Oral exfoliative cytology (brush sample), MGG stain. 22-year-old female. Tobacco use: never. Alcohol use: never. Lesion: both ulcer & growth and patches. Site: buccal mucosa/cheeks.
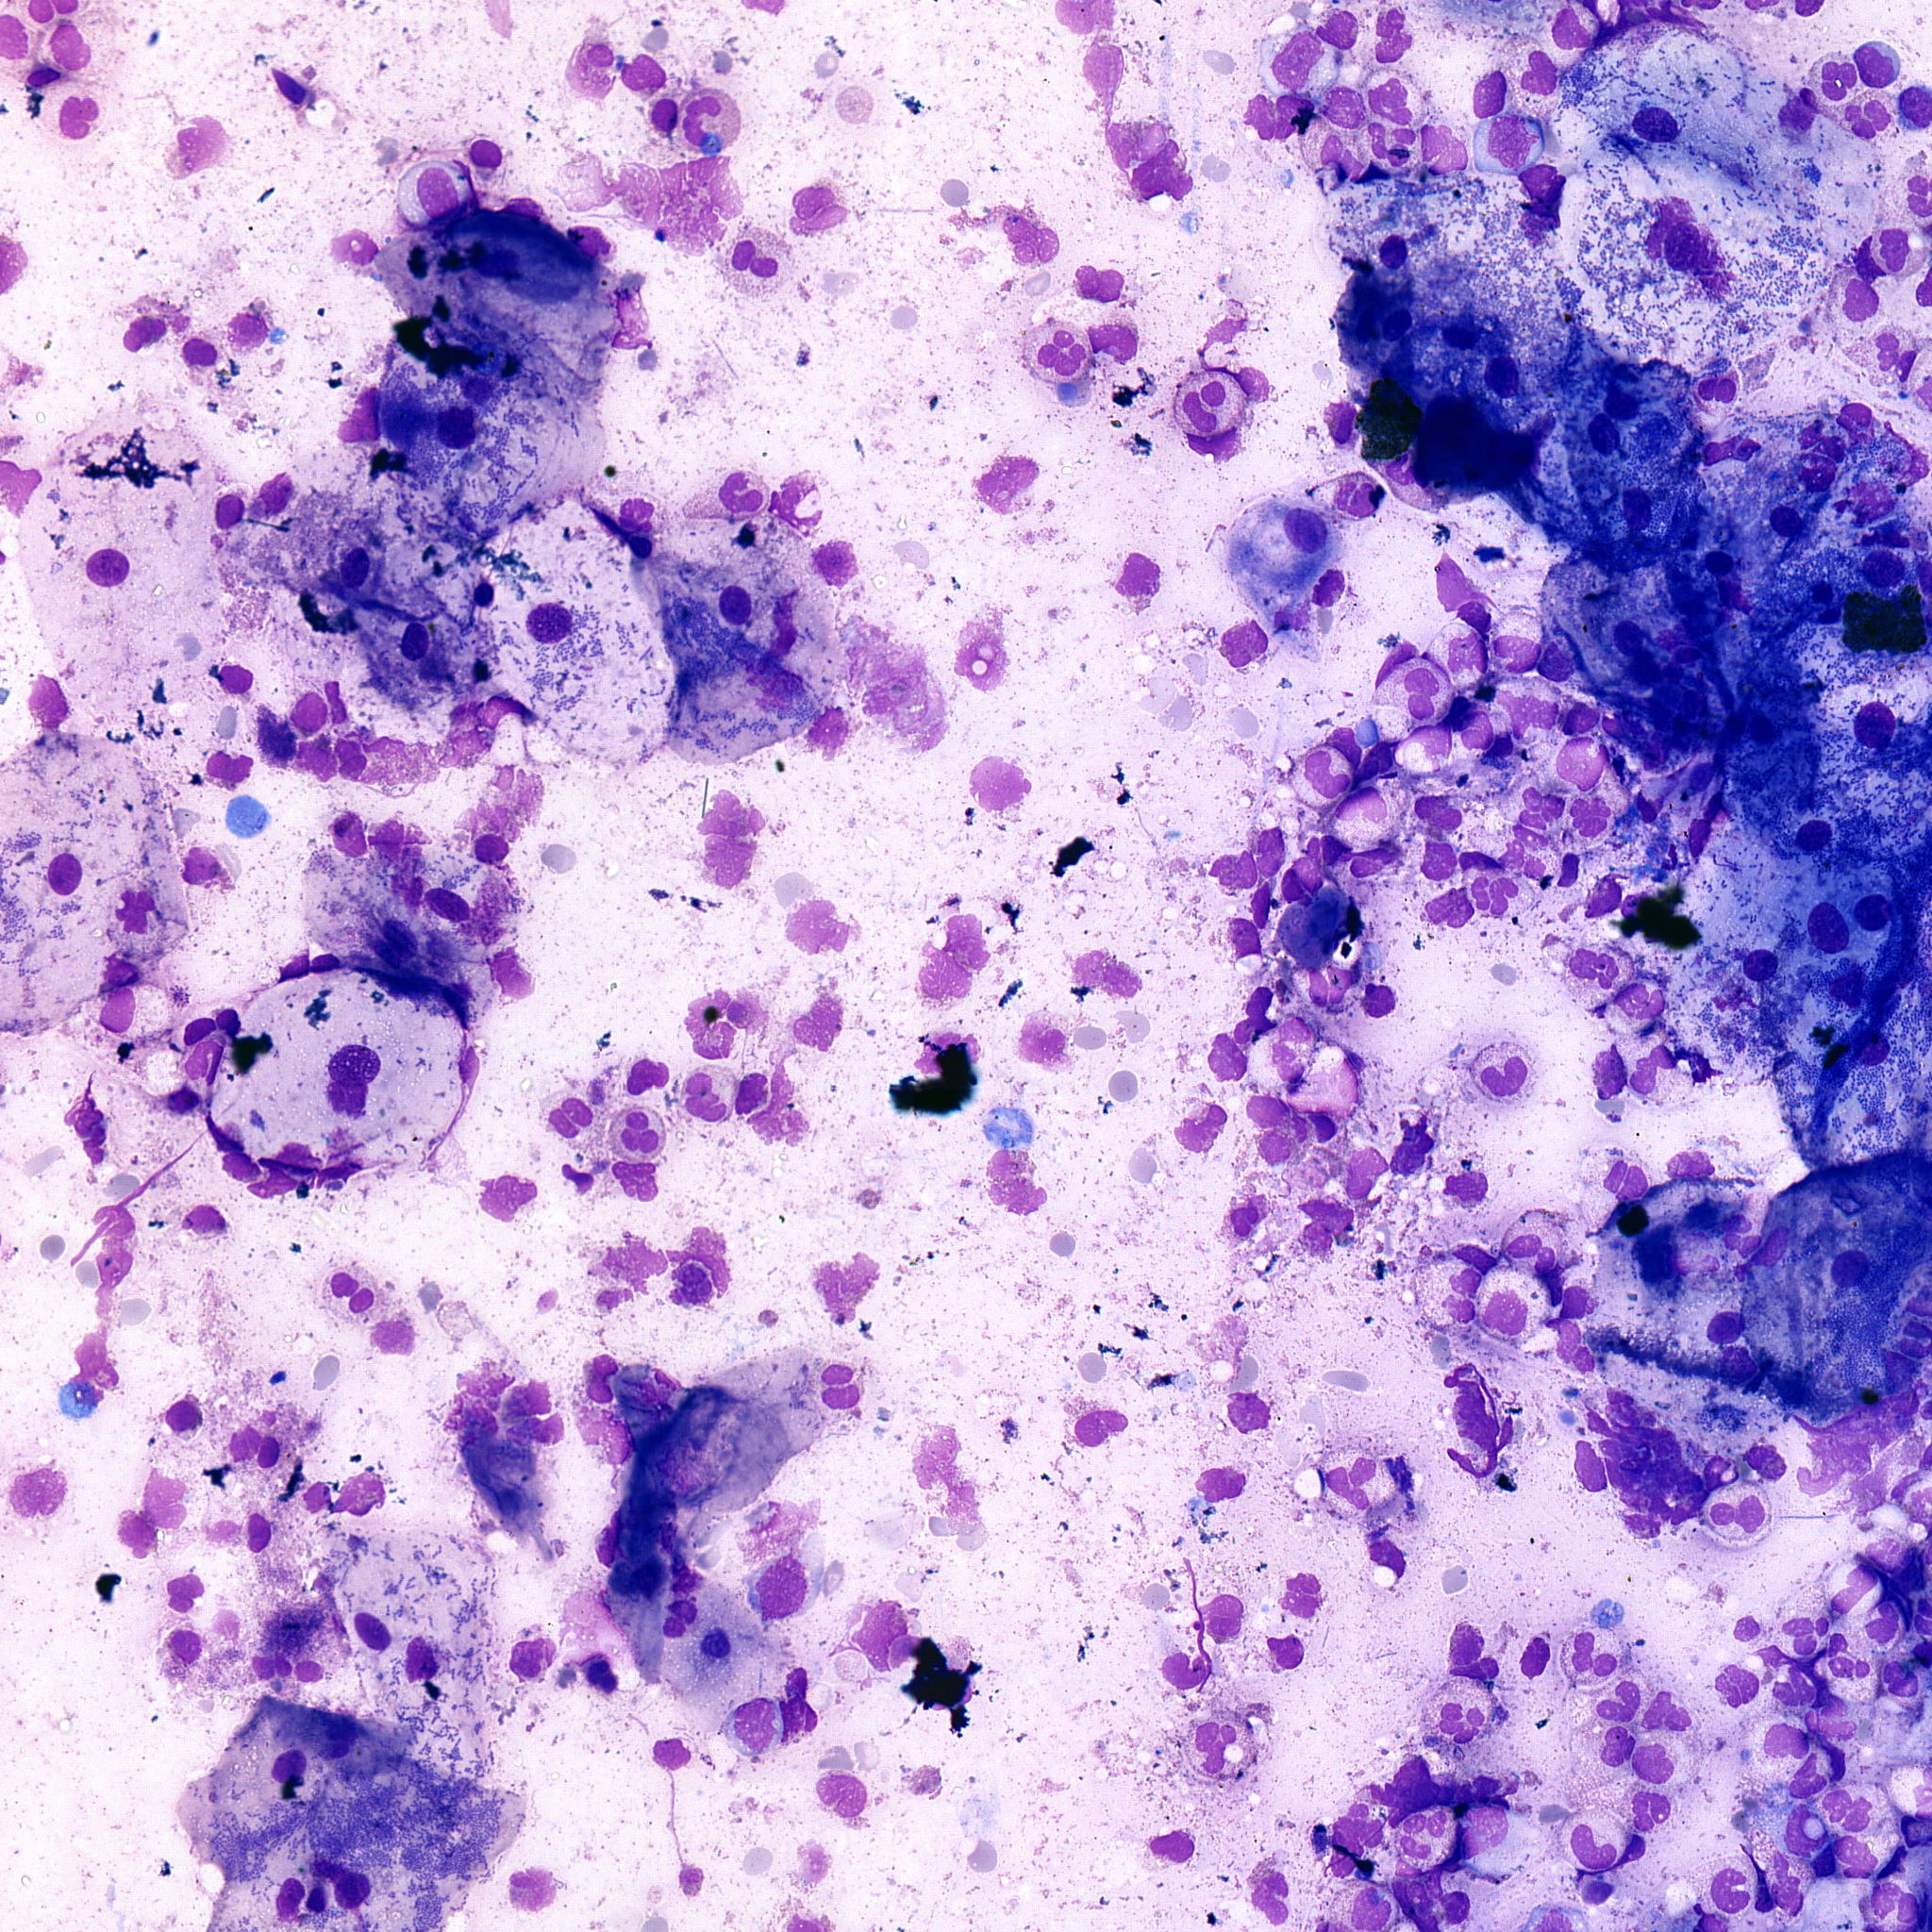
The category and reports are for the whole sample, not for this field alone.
The sample was graded category II or III on a scale from I to IV: mild changes up to atypical or suspicious cells, not definitely malignant.
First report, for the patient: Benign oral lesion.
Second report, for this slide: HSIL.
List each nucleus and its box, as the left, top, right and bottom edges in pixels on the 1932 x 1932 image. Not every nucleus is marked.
Nuclei: left=1631, top=106, right=1680, bottom=142; left=467, top=241, right=520, bottom=280; left=1441, top=320, right=1479, bottom=351; left=1484, top=355, right=1518, bottom=396; left=1604, top=385, right=1640, bottom=419; left=436, top=406, right=475, bottom=448; left=1588, top=412, right=1619, bottom=454; left=1769, top=504, right=1802, bottom=537; left=340, top=548, right=369, bottom=590; left=1862, top=552, right=1905, bottom=589; left=719, top=586, right=751, bottom=625; left=527, top=605, right=572, bottom=642; left=1615, top=621, right=1641, bottom=656; left=399, top=623, right=428, bottom=660; left=1854, top=700, right=1897, bottom=748; left=1795, top=819, right=1832, bottom=850; left=1854, top=894, right=1891, bottom=930; left=1807, top=902, right=1848, bottom=953; left=1742, top=949, right=1777, bottom=983; left=1848, top=1025, right=1889, bottom=1065; left=327, top=1044, right=380, bottom=1088; left=1831, top=1250, right=1868, bottom=1287; left=1707, top=1311, right=1743, bottom=1343; left=701, top=1627, right=731, bottom=1658; left=272, top=1749, right=306, bottom=1782; left=335, top=1872, right=370, bottom=1908; left=275, top=1877, right=305, bottom=1921